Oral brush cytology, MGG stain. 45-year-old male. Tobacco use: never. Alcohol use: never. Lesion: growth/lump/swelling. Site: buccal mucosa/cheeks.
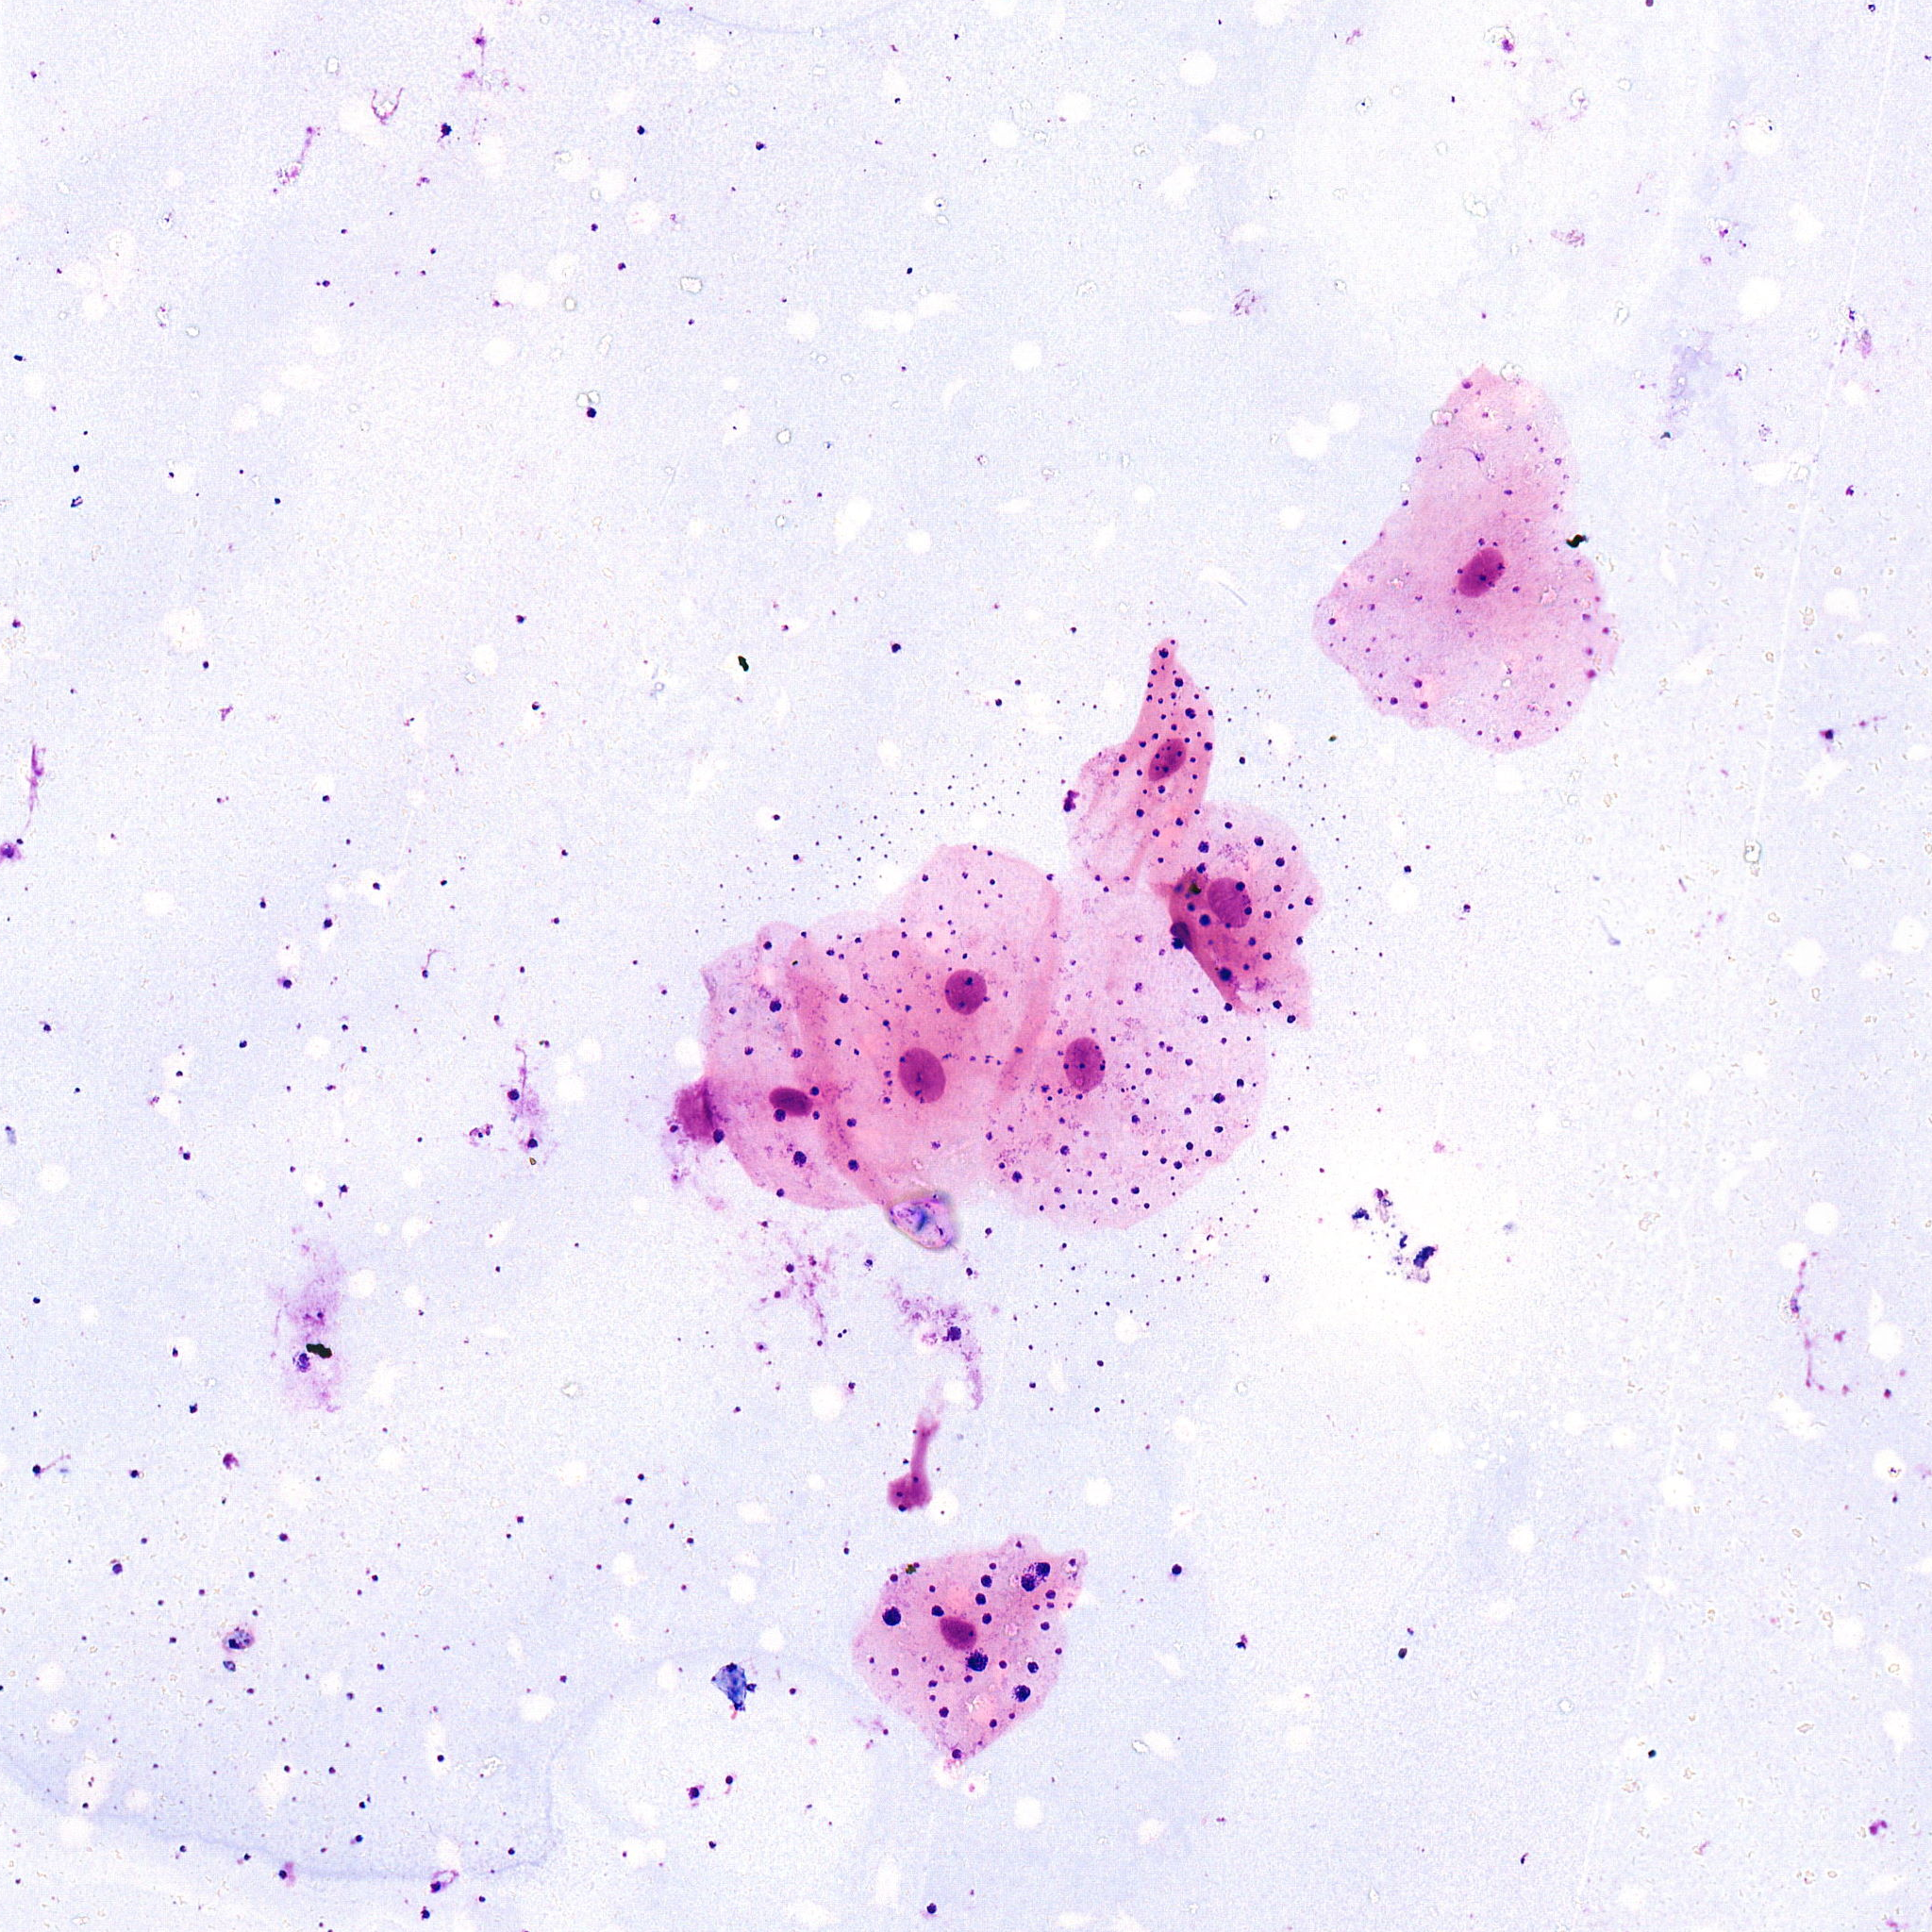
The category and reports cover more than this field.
Sample category I (scale I to IV): normal or benign squamous epithelial cells, no cytological atypia.
Patient's initial cytology report: Normal.
Review of this slide: Normal.
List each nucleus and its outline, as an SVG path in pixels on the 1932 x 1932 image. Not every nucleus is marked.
Nucleus at d="M1457 581L1459 596L1470 600L1484 599L1503 575L1505 567V555L1503 551L1495 548L1484 549L1463 567Z"
Nucleus at d="M1149 764V779L1151 782L1165 780L1188 763L1190 760V747L1180 737H1173L1155 750Z"
Nucleus at d="M1208 891V905L1211 911L1228 927H1243L1250 922L1252 919L1250 893L1241 881L1232 877L1220 878L1212 882Z"
Nucleus at d="M942 982L943 1000L951 1009L958 1014L971 1015L987 997V977L974 971L956 970L947 974Z"
Nucleus at d="M1063 1051L1066 1074L1071 1086L1079 1092H1091L1106 1075L1108 1060L1105 1052L1098 1042L1091 1039H1075Z"
Nucleus at d="M898 1062L899 1083L903 1092L908 1098L921 1104H930L943 1094L946 1088L944 1071L940 1059L932 1051L927 1048L910 1049L901 1056Z"
Nucleus at d="M770 1095L771 1105L788 1114L806 1115L811 1110L809 1096L799 1090L776 1088L773 1090Z"
Nucleus at d="M939 1623V1630L955 1651L969 1653L978 1644V1636L972 1623L962 1621L952 1614L945 1615Z"